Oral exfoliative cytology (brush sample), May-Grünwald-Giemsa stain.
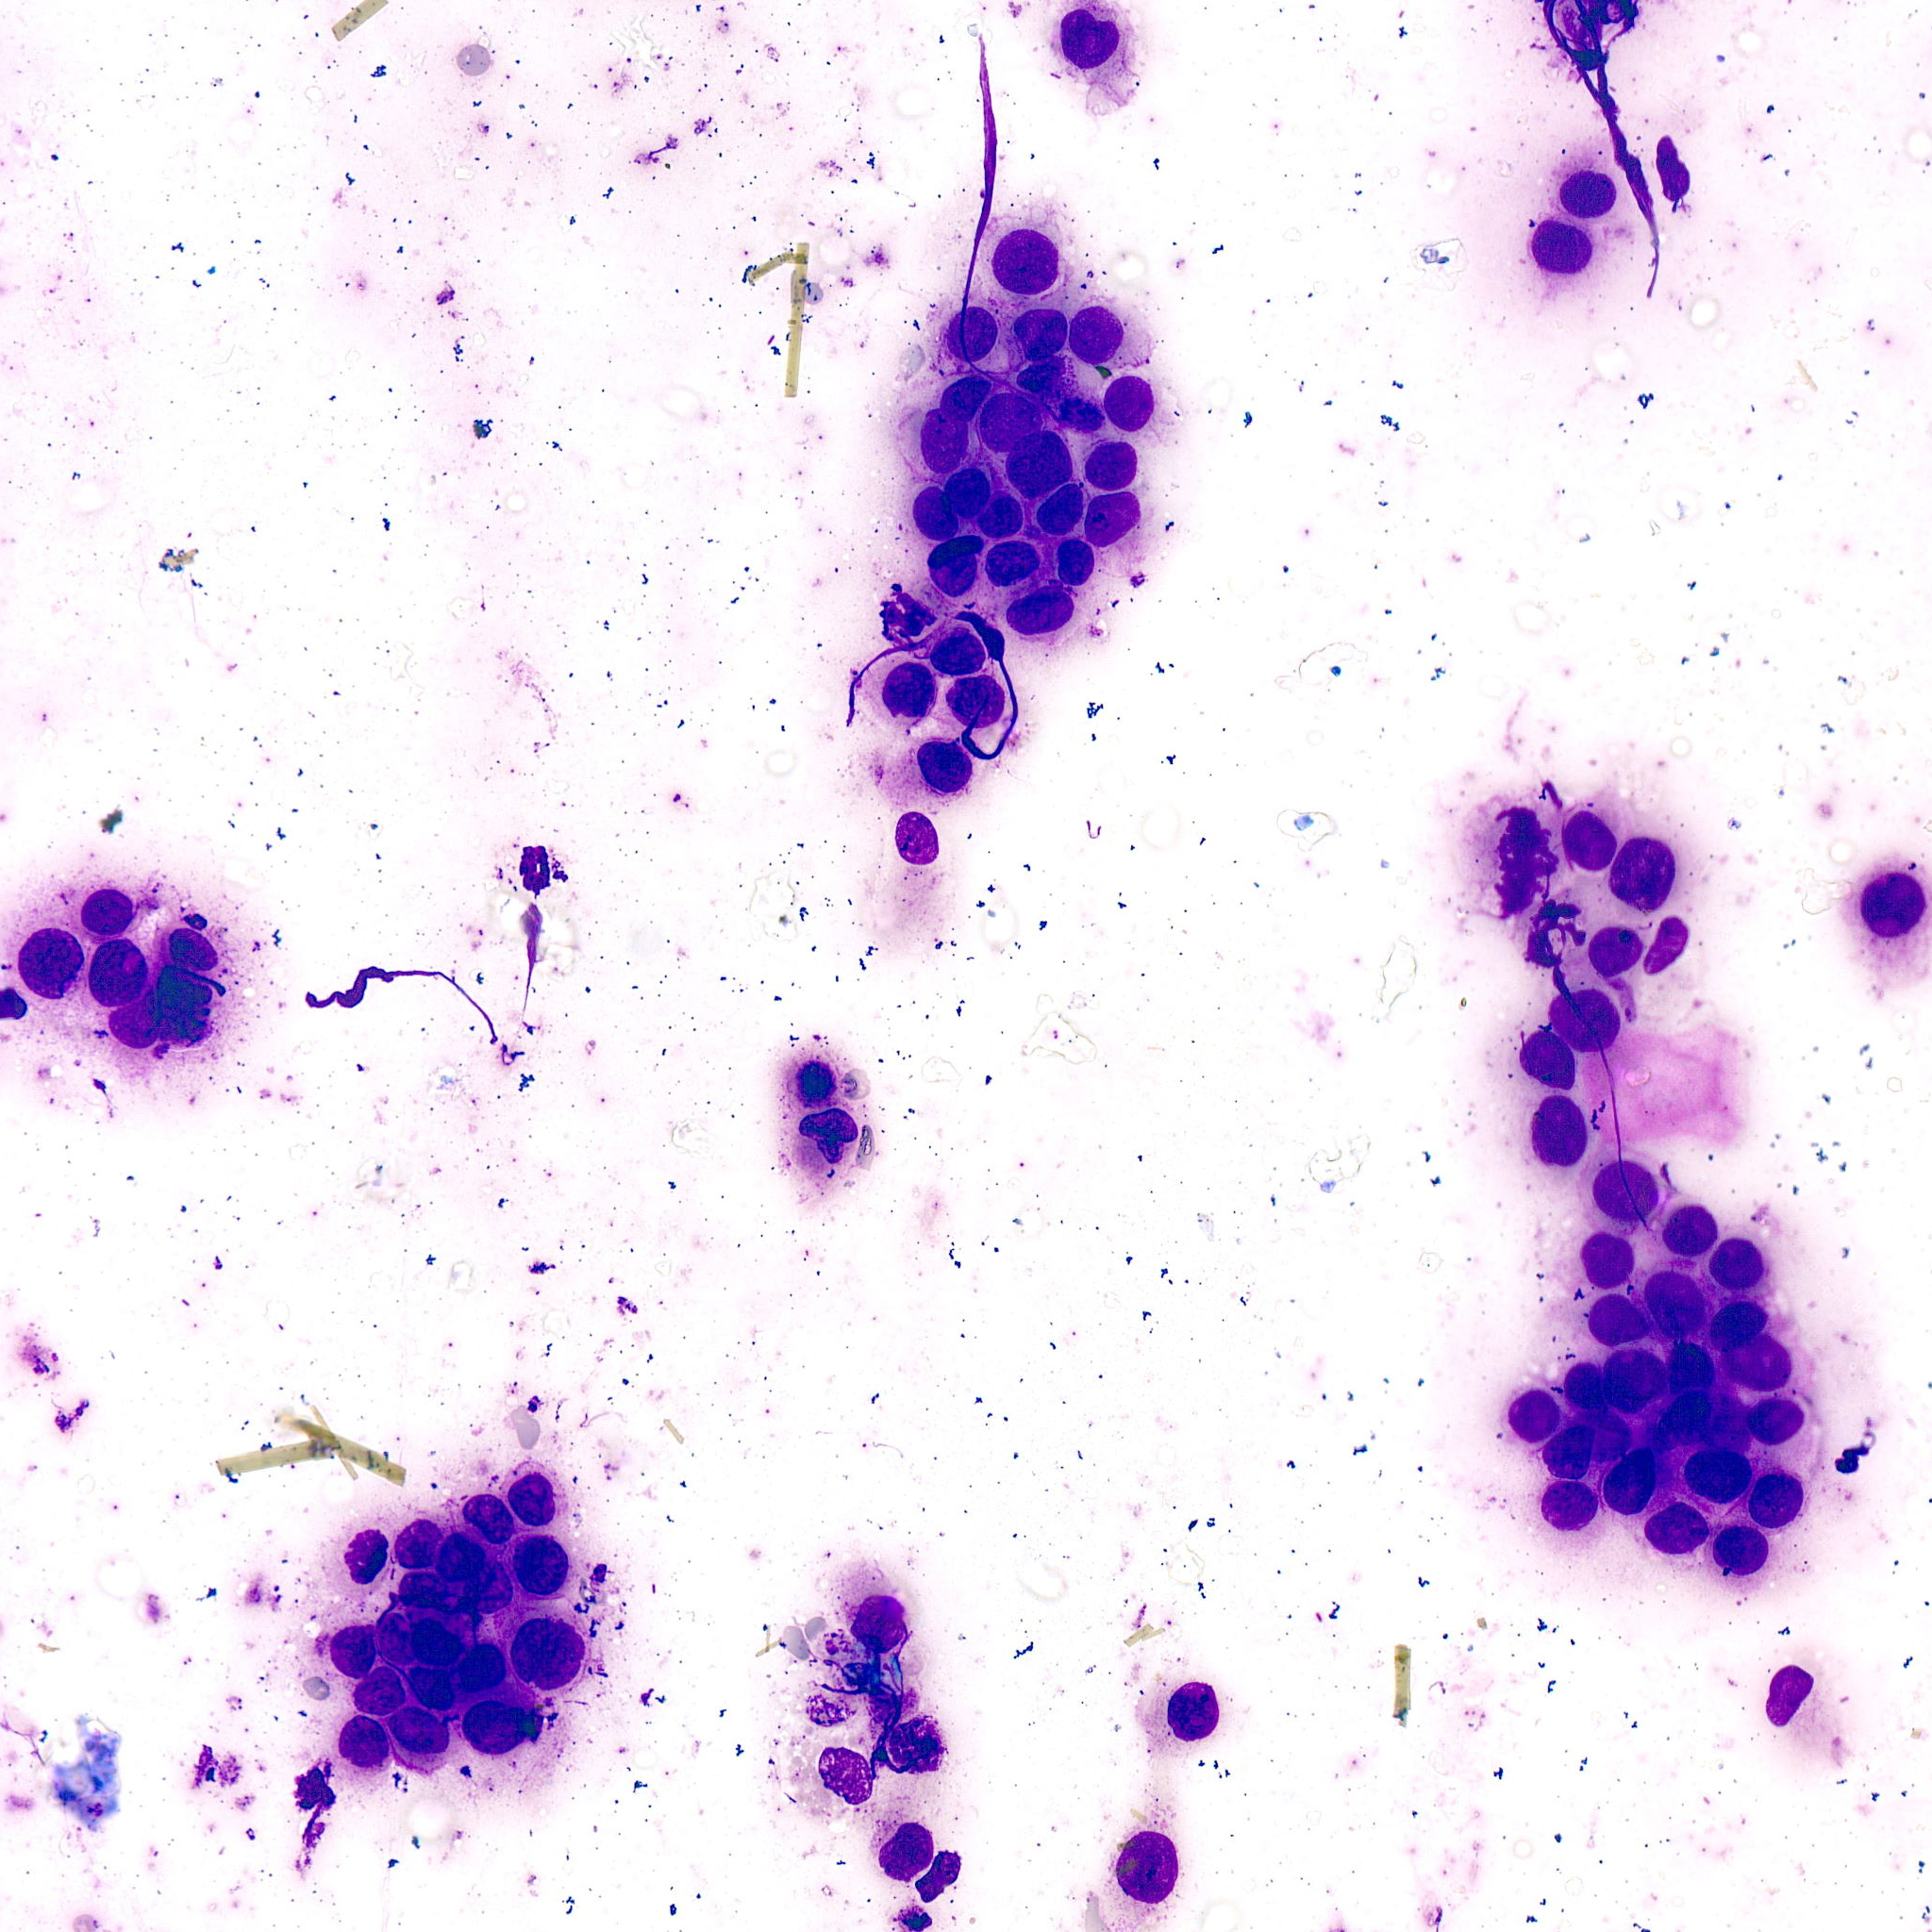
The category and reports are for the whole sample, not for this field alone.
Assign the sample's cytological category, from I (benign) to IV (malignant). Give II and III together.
Category IV: malignant cells with marked atypia.
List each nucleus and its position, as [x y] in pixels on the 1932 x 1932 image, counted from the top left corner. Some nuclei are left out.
Nuclei: [1090 39]; [1672 169]; [1587 194]; [1561 246]; [1024 262]; [1041 334]; [973 334]; [1096 335]; [966 399]; [1129 403]; [1081 414]; [1009 424]; [943 441]; [1039 465]; [1110 465]; [969 493]; [1060 508]; [935 513]; [1001 516]; [1112 519]; [1075 562]; [1012 563]; [957 565]; [1040 610]; [958 654]; [908 691]; [976 702]; [944 767]; [1589 840]; [1642 874]; [1893 905]; [108 912]; [192 948]; [1616 951]; [50 963]; [118 974]; [182 1003]; [1585 1022]; [132 1025]; [1547 1058]; [816 1082]; [1559 1130]; [1625 1191]; [1690 1230]; [1607 1260]; [1737 1264]; [1675 1303]; [1618 1320]; [1738 1324]; [1756 1361]; [1691 1366]; [1635 1381]; [1584 1385]; [1534 1416]; [1684 1421]; [1776 1421]; [1613 1437]; [1567 1451]; [1717 1476]; [1629 1481]; [531 1499]; [1776 1500]; [1569 1505]; [488 1518]; [1676 1528]; [418 1544]; [1740 1550]; [463 1556]; [366 1556]; [541 1565]; [425 1588]; [496 1588]; [394 1640]; [437 1642]; [352 1651]; [547 1653]; [481 1668]; [432 1688]; [380 1690]; [1790 1696]; [1192 1711]; [494 1727]; [418 1731]; [363 1741]; [916 1744]; [845 1775]; [907 1851]; [1147 1867]
Original report on the patient: Cancer.
Later read of this slide: SCC.